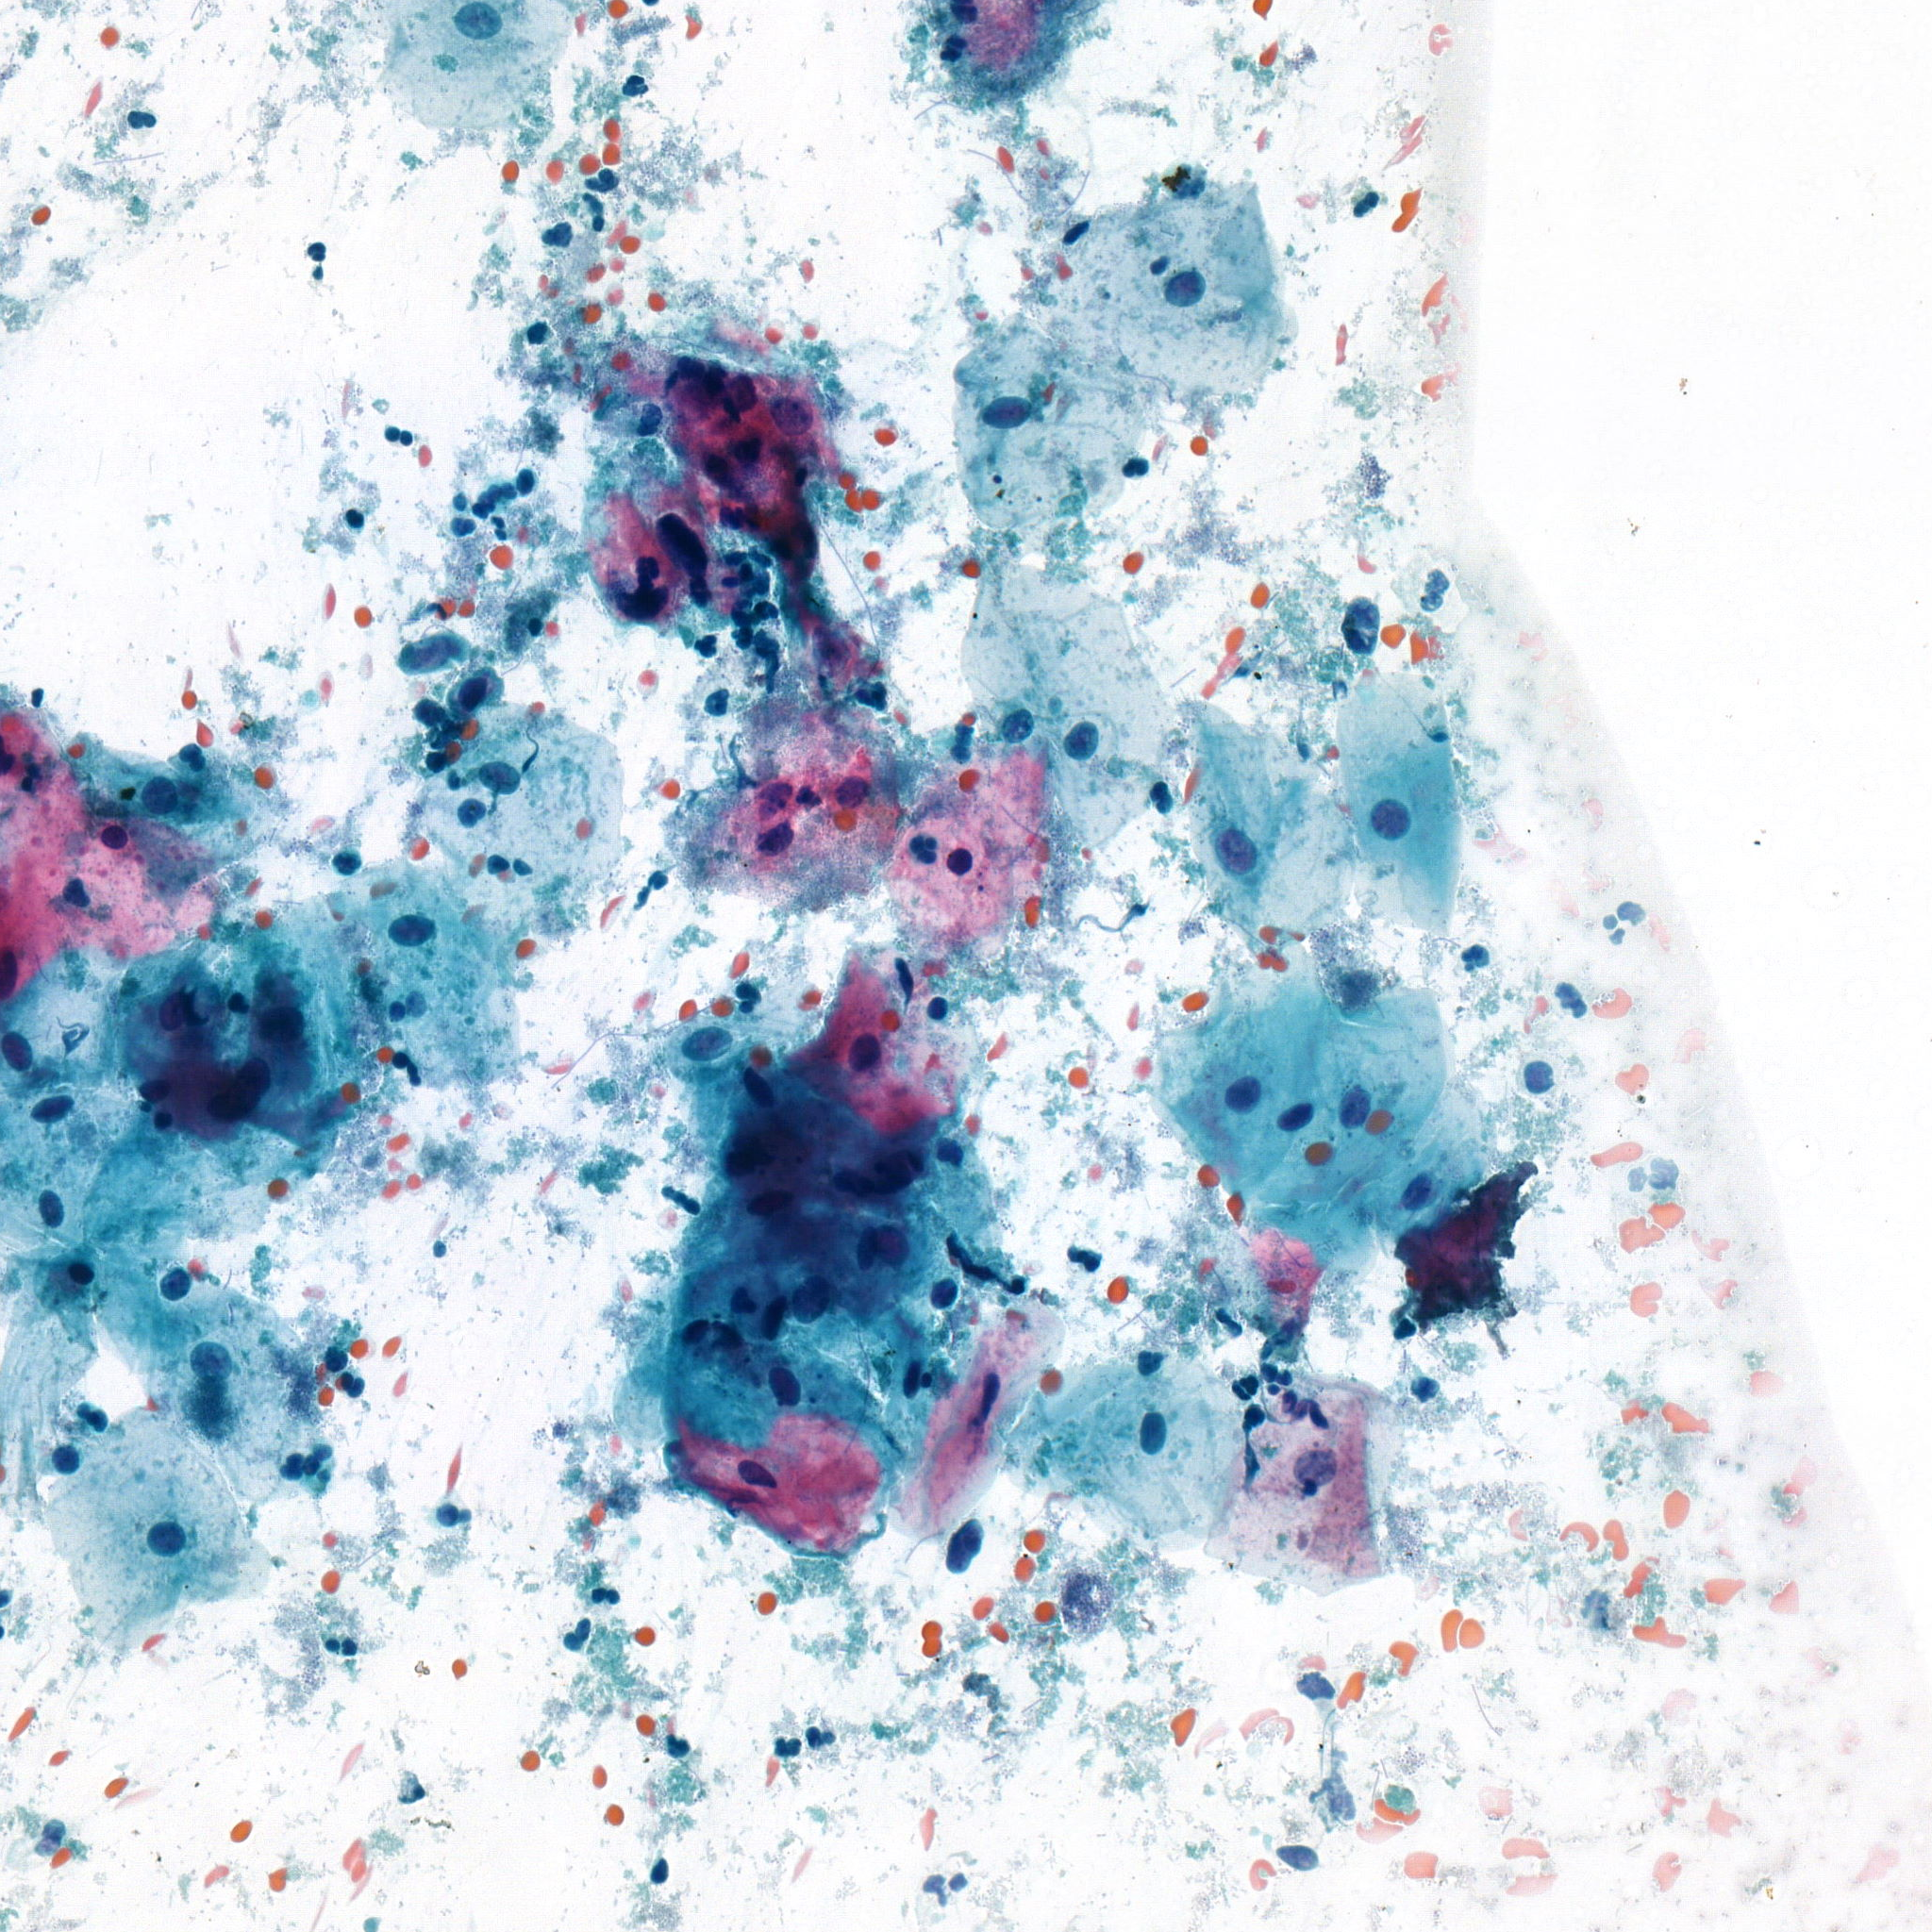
Brush smear from the mouth, Pap stain.
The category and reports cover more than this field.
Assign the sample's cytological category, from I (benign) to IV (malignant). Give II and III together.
Category II or III: mild changes up to atypical or suspicious cells, not definitely malignant.
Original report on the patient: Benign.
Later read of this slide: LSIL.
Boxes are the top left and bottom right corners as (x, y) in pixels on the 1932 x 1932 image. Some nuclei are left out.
Nuclei: (952, 0), (974, 22); (453, 1), (501, 39); (1164, 268), (1204, 306); (728, 375), (757, 414); (980, 395), (1029, 426); (770, 398), (814, 437); (658, 513), (706, 575); (617, 587), (668, 622); (458, 676), (489, 711); (1062, 722), (1098, 759); (477, 761), (521, 797); (142, 776), (178, 814); (1370, 799), (1409, 839); (99, 825), (127, 849); (1213, 824), (1257, 874); (946, 848), (973, 875); (62, 877), (89, 907); (388, 914), (435, 945); (407, 991), (427, 1017); (157, 989), (194, 1030); (257, 1007), (304, 1042); (681, 1026), (731, 1060); (0, 1030), (32, 1070); (849, 1033), (879, 1071); (742, 1065), (774, 1102); (140, 1082), (169, 1101); (1224, 1075), (1260, 1113); (1339, 1085), (1370, 1126); (31, 1095), (73, 1122); (1276, 1102), (1313, 1130); (936, 1138), (962, 1165); (1399, 1173), (1432, 1210); (747, 1194), (792, 1215); (38, 1190), (63, 1227); (877, 1227), (908, 1266); (857, 1229), (877, 1269); (67, 1261), (93, 1285); (161, 1268), (191, 1300); (930, 1277), (958, 1307); (791, 1291), (829, 1322); (681, 1319), (708, 1344); (190, 1341), (232, 1381); (903, 1359), (920, 1396); (768, 1367), (800, 1405); (973, 1372), (999, 1424); (1140, 1412), (1165, 1455); (1293, 1450), (1337, 1484); (737, 1459), (775, 1487); (146, 1521), (186, 1556)